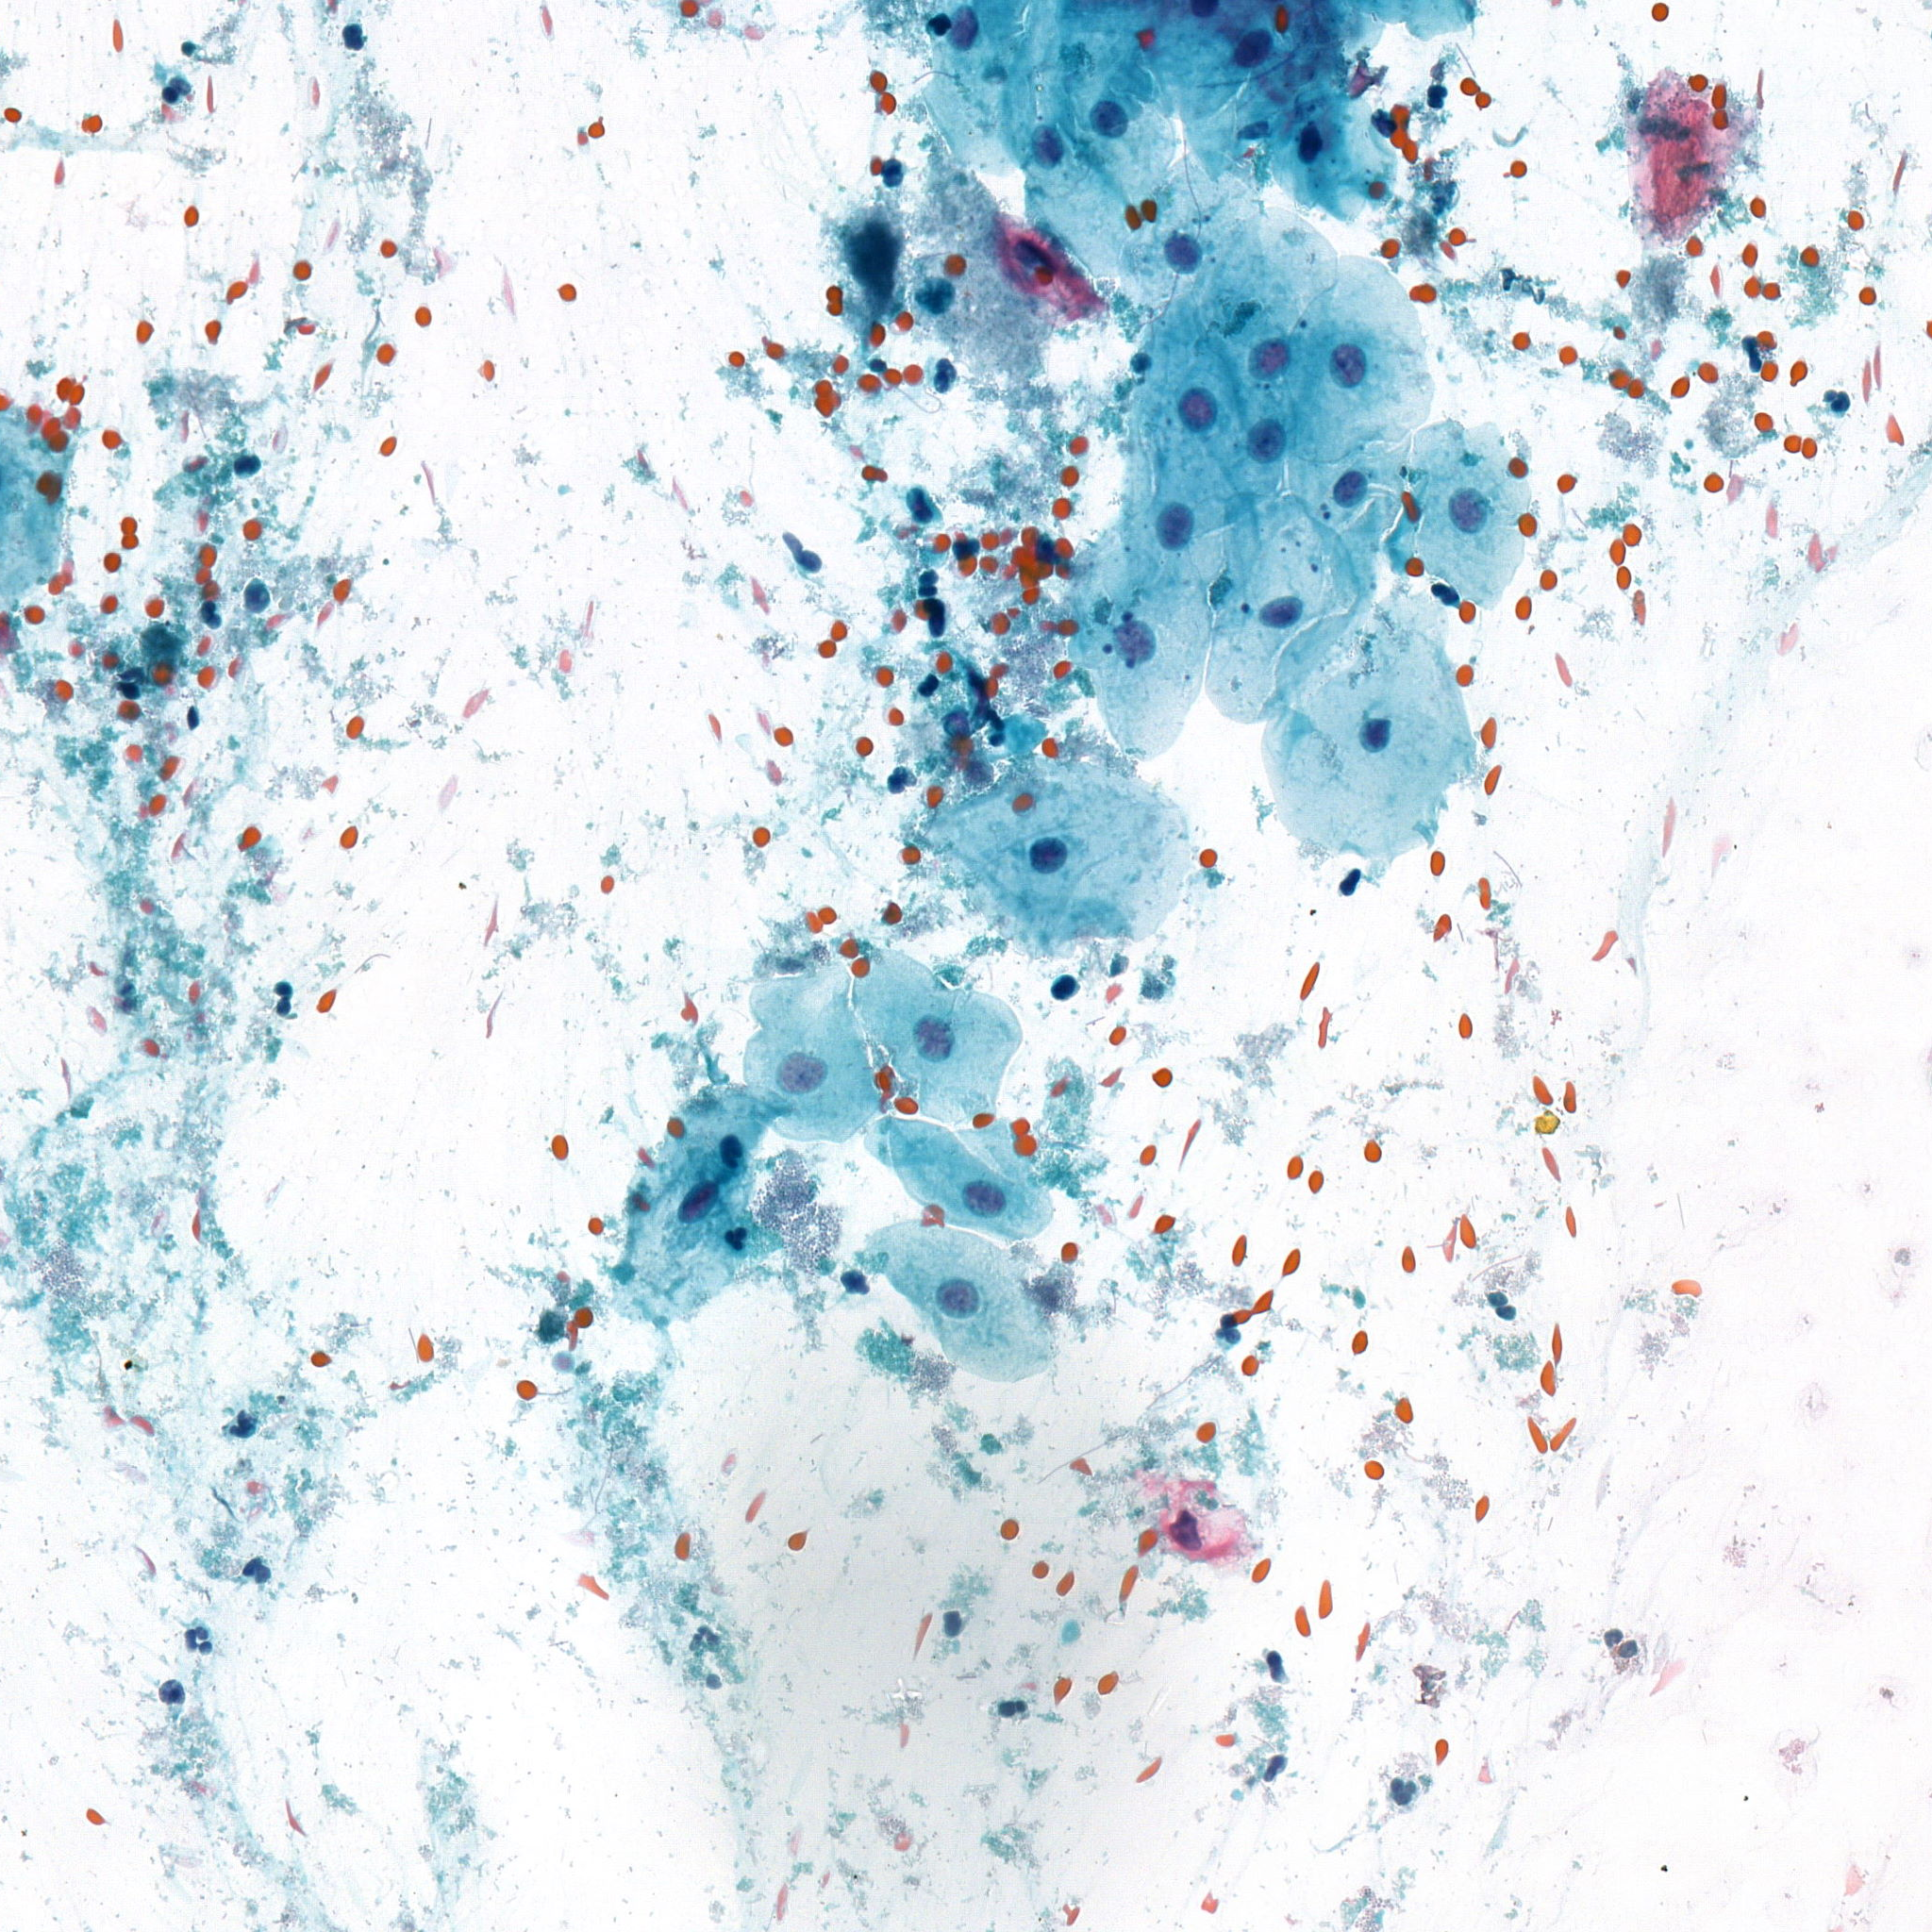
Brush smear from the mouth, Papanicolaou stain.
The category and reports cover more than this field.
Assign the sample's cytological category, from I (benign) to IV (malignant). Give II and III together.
Category II or III: changes from mild to suspicious, short of a definite malignant diagnosis.
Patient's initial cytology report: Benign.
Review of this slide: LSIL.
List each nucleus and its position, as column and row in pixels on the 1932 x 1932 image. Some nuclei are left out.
Nuclei: column 1205, row 8; column 963, row 27; column 1251, row 48; column 1108, row 118; column 1309, row 142; column 1047, row 146; column 1182, row 252; column 934, row 295; column 1268, row 357; column 1348, row 365; column 1197, row 408; column 1266, row 439; column 1349, row 486; column 1467, row 511; column 1174, row 525; column 1280, row 610; column 1134, row 640; column 1375, row 734; column 1047, row 855; column 932, row 1037; column 801, row 1072; column 730, row 1151; column 984, row 1199; column 699, row 1201; column 957, row 1297